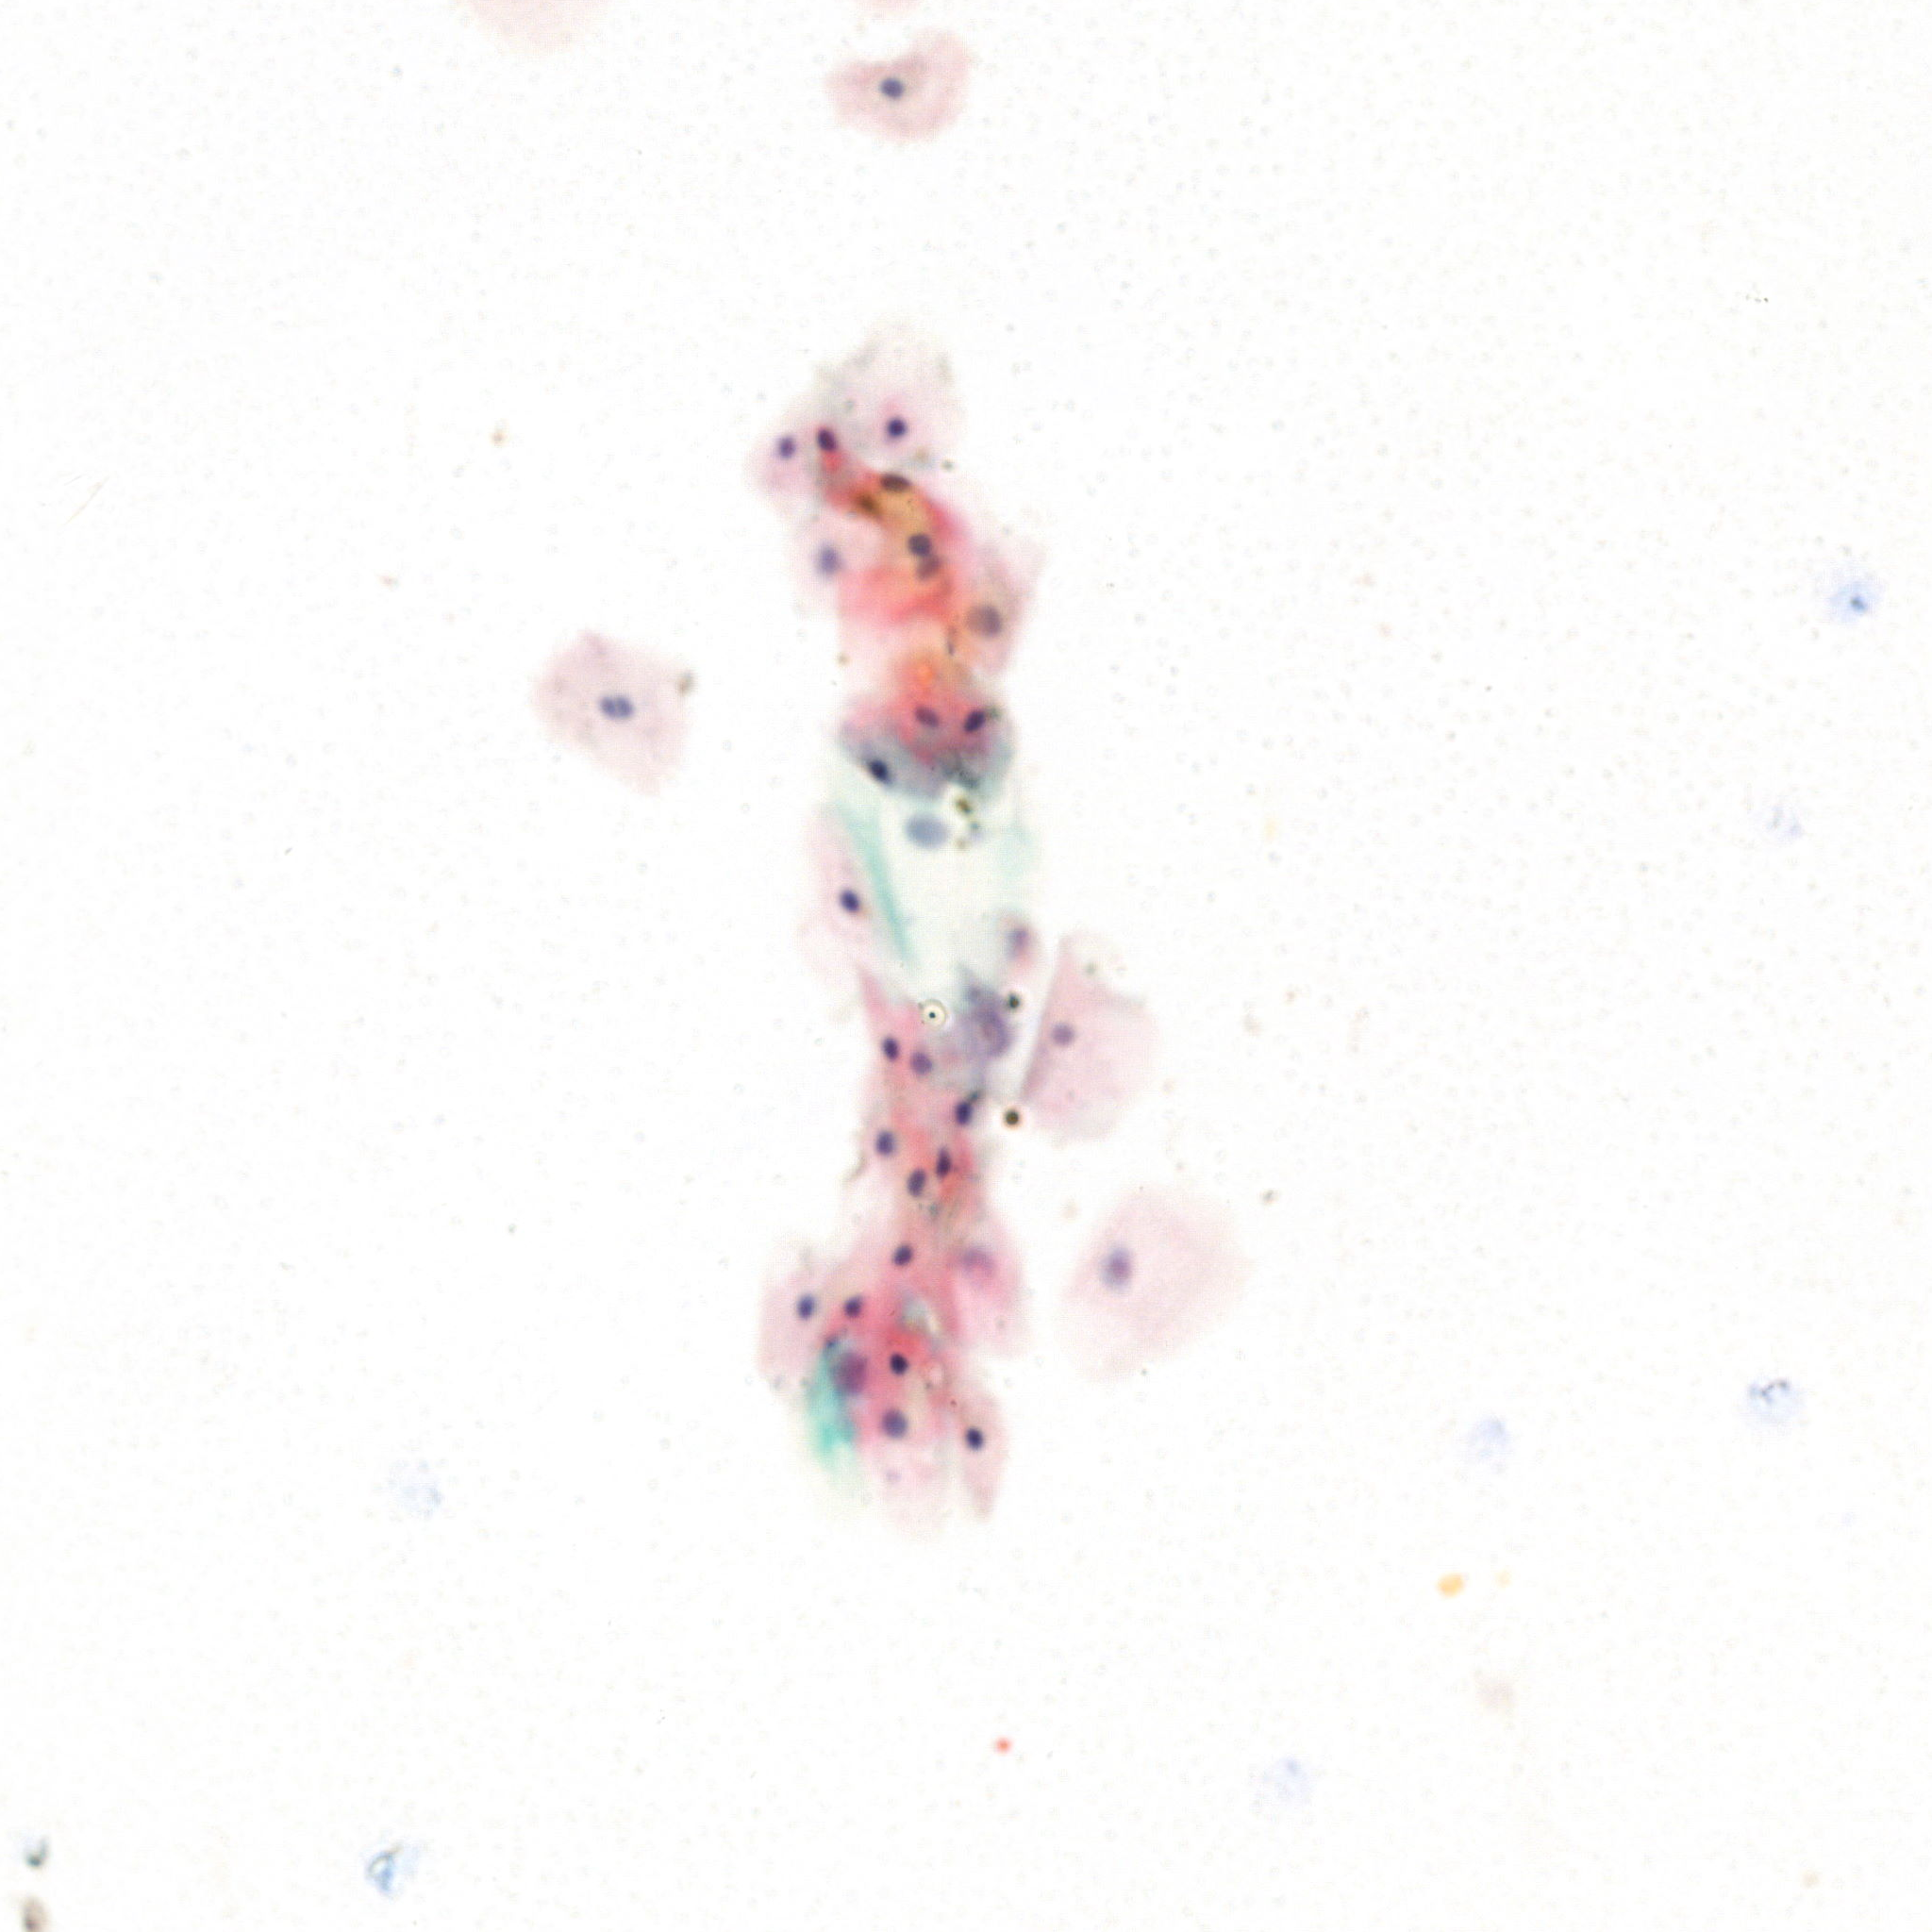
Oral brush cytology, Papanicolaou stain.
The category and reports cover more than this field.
Sample category I (scale I to IV): normal or benign squamous epithelial cells, no cytological atypia.
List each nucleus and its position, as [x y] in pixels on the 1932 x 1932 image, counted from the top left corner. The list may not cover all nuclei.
Nuclei: [892 87]; [897 427]; [827 439]; [787 447]; [896 483]; [920 543]; [829 558]; [930 566]; [983 620]; [925 716]; [974 721]; [879 771]; [850 901]; [1063 1034]; [891 1048]; [920 1065]; [963 1114]; [884 1143]; [943 1164]; [916 1182]; [903 1255]; [1120 1266]; [806 1306]; [853 1307]; [899 1363]; [895 1424]; [974 1440]
First report, for the patient: Absence of atypical or abnormal cells.
Second report, for this slide: Normal.